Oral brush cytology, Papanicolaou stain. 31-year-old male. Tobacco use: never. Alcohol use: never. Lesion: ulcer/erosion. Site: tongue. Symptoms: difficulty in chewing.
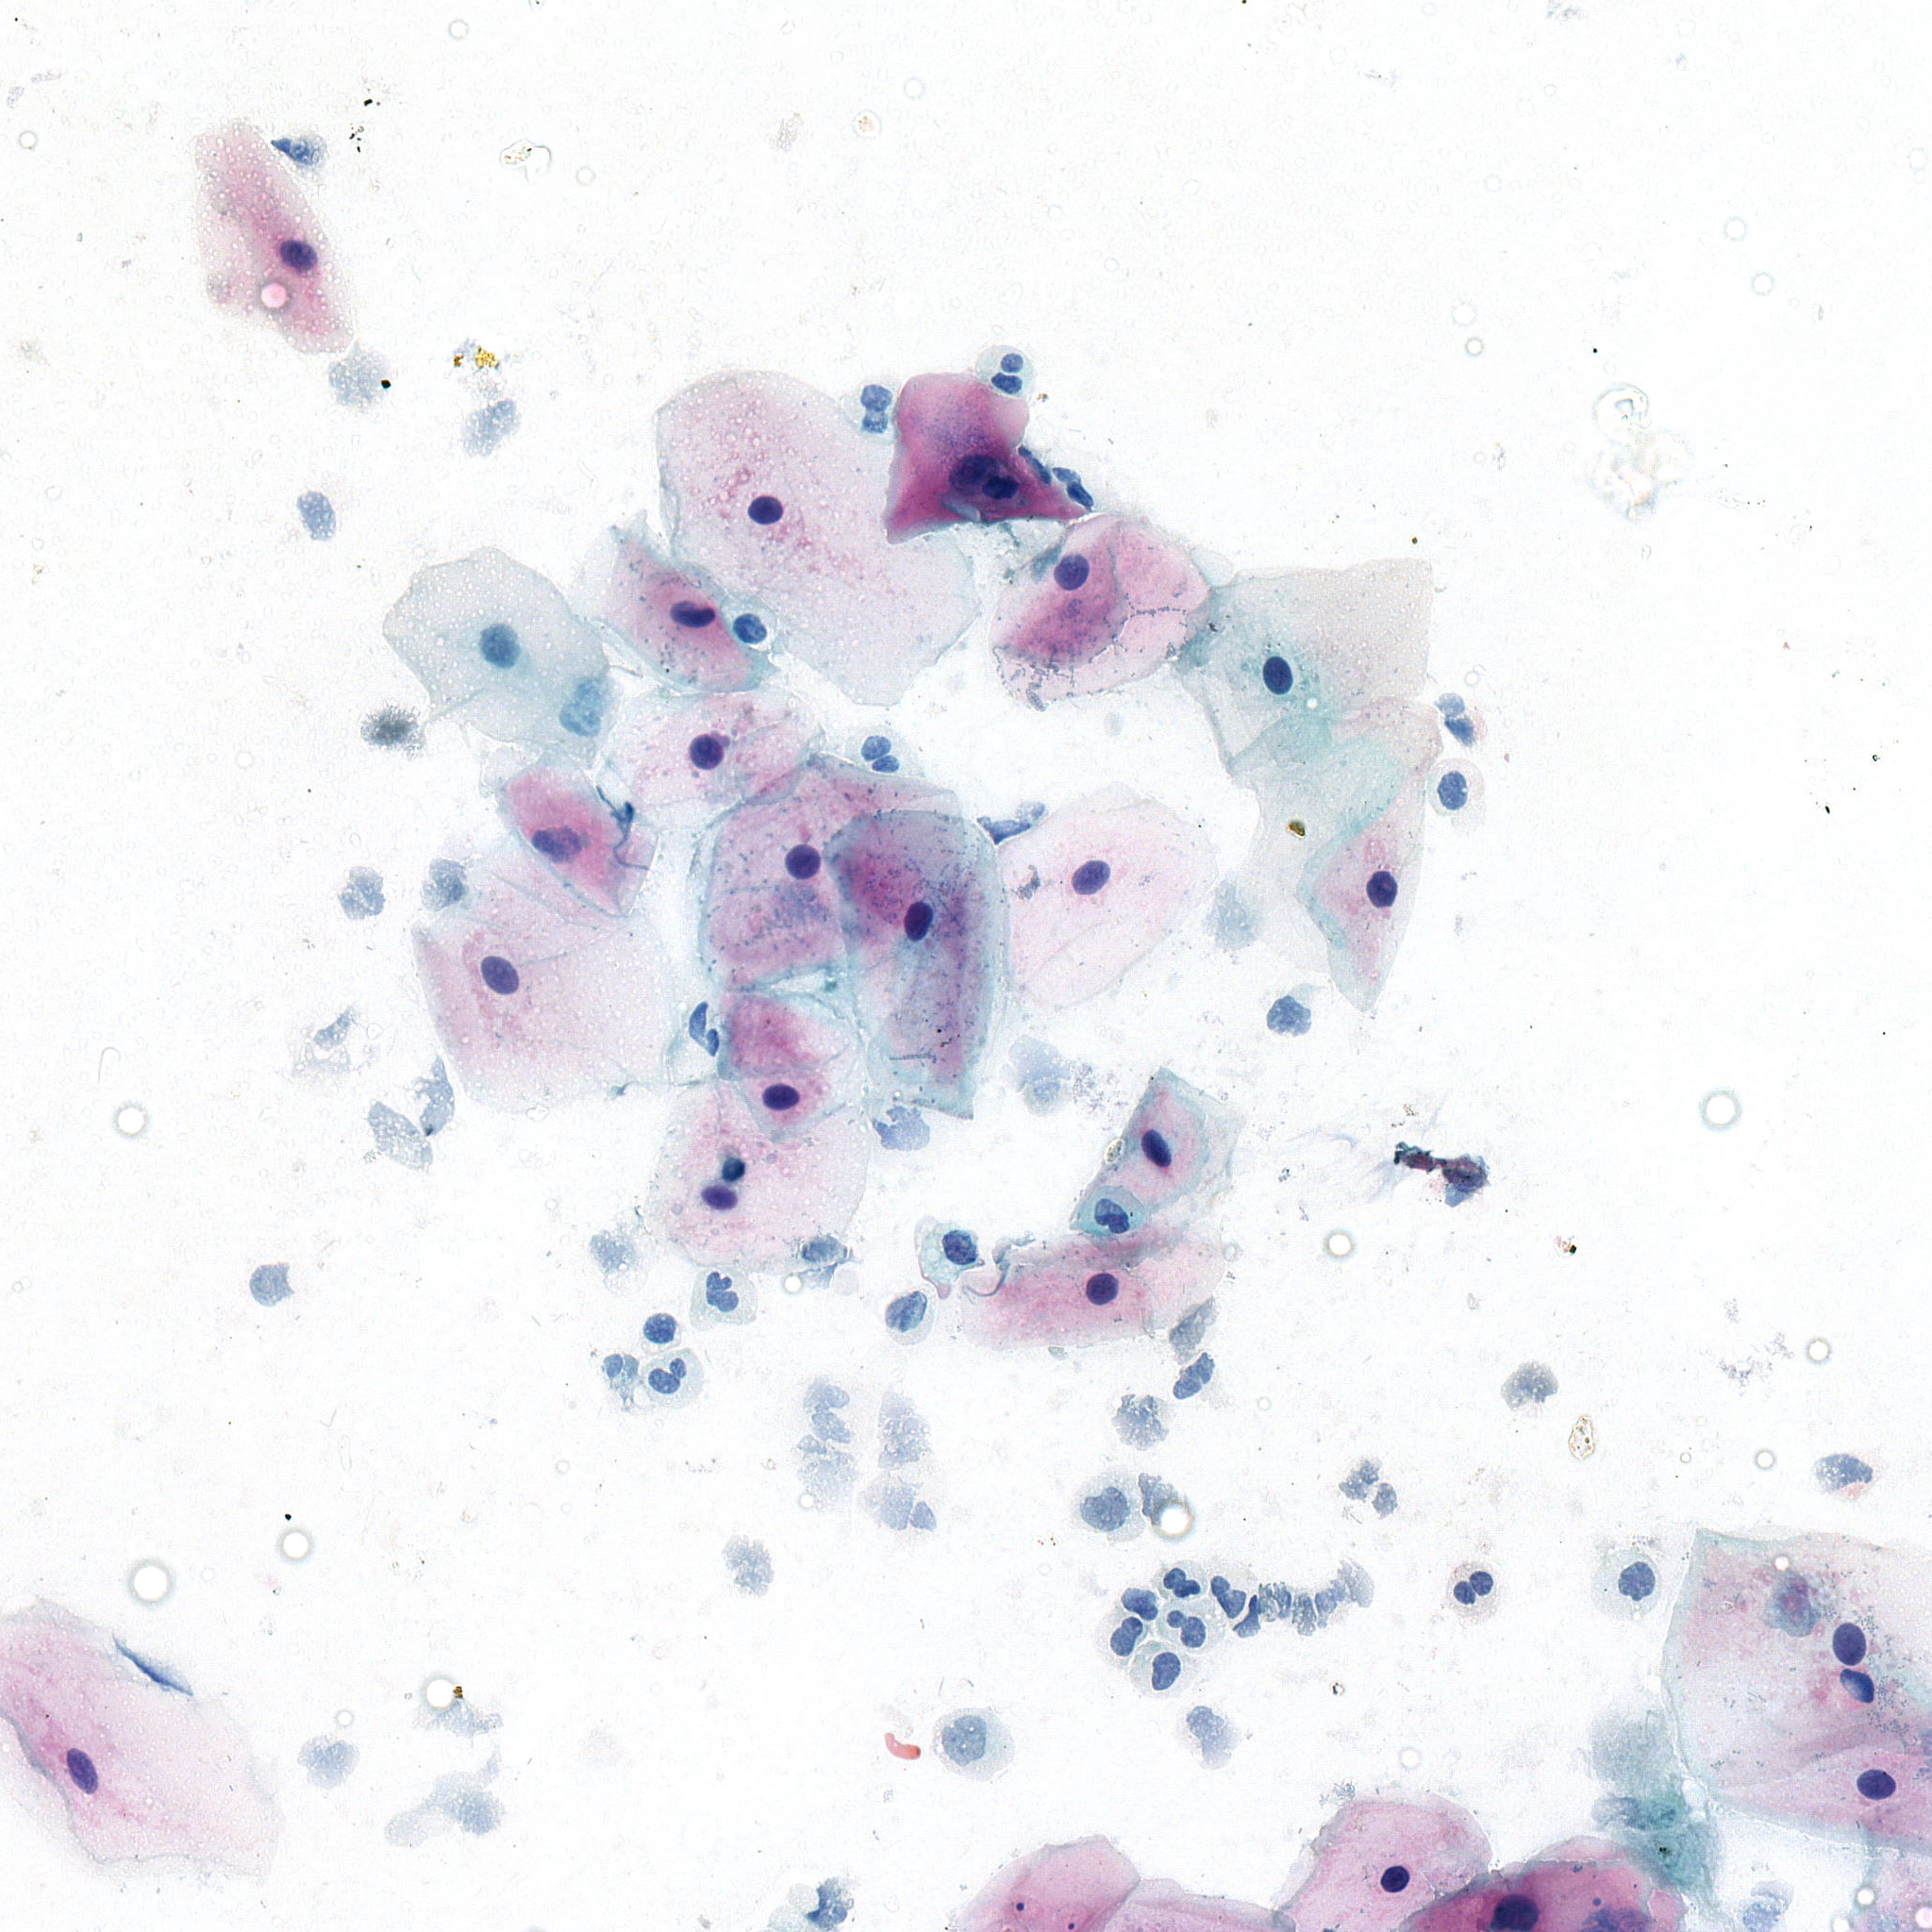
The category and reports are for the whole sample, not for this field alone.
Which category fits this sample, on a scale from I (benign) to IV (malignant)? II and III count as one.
Category II or III: mild changes up to atypical or suspicious cells, not definitely malignant.
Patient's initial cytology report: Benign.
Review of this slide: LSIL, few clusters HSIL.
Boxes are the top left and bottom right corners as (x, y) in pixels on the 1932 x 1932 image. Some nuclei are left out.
Nuclei: (279, 239), (317, 272); (952, 455), (999, 494); (984, 476), (1020, 499); (747, 495), (782, 525); (1054, 554), (1089, 590); (670, 601), (715, 627); (479, 623), (520, 667); (1262, 656), (1292, 694); (689, 733), (727, 769); (534, 828), (580, 862); (785, 844), (821, 878); (1074, 860), (1111, 895); (1366, 870), (1397, 908); (904, 901), (933, 941); (481, 957), (519, 993); (762, 1083), (799, 1110); (1141, 1129), (1171, 1167); (701, 1184), (737, 1209); (1094, 1198), (1129, 1233); (1085, 1273), (1118, 1305); (1832, 1623), (1866, 1665); (1840, 1668), (1874, 1702); (66, 1748), (98, 1793); (1857, 1769), (1895, 1800); (1380, 1865), (1409, 1892); (1490, 1894), (1538, 1931)